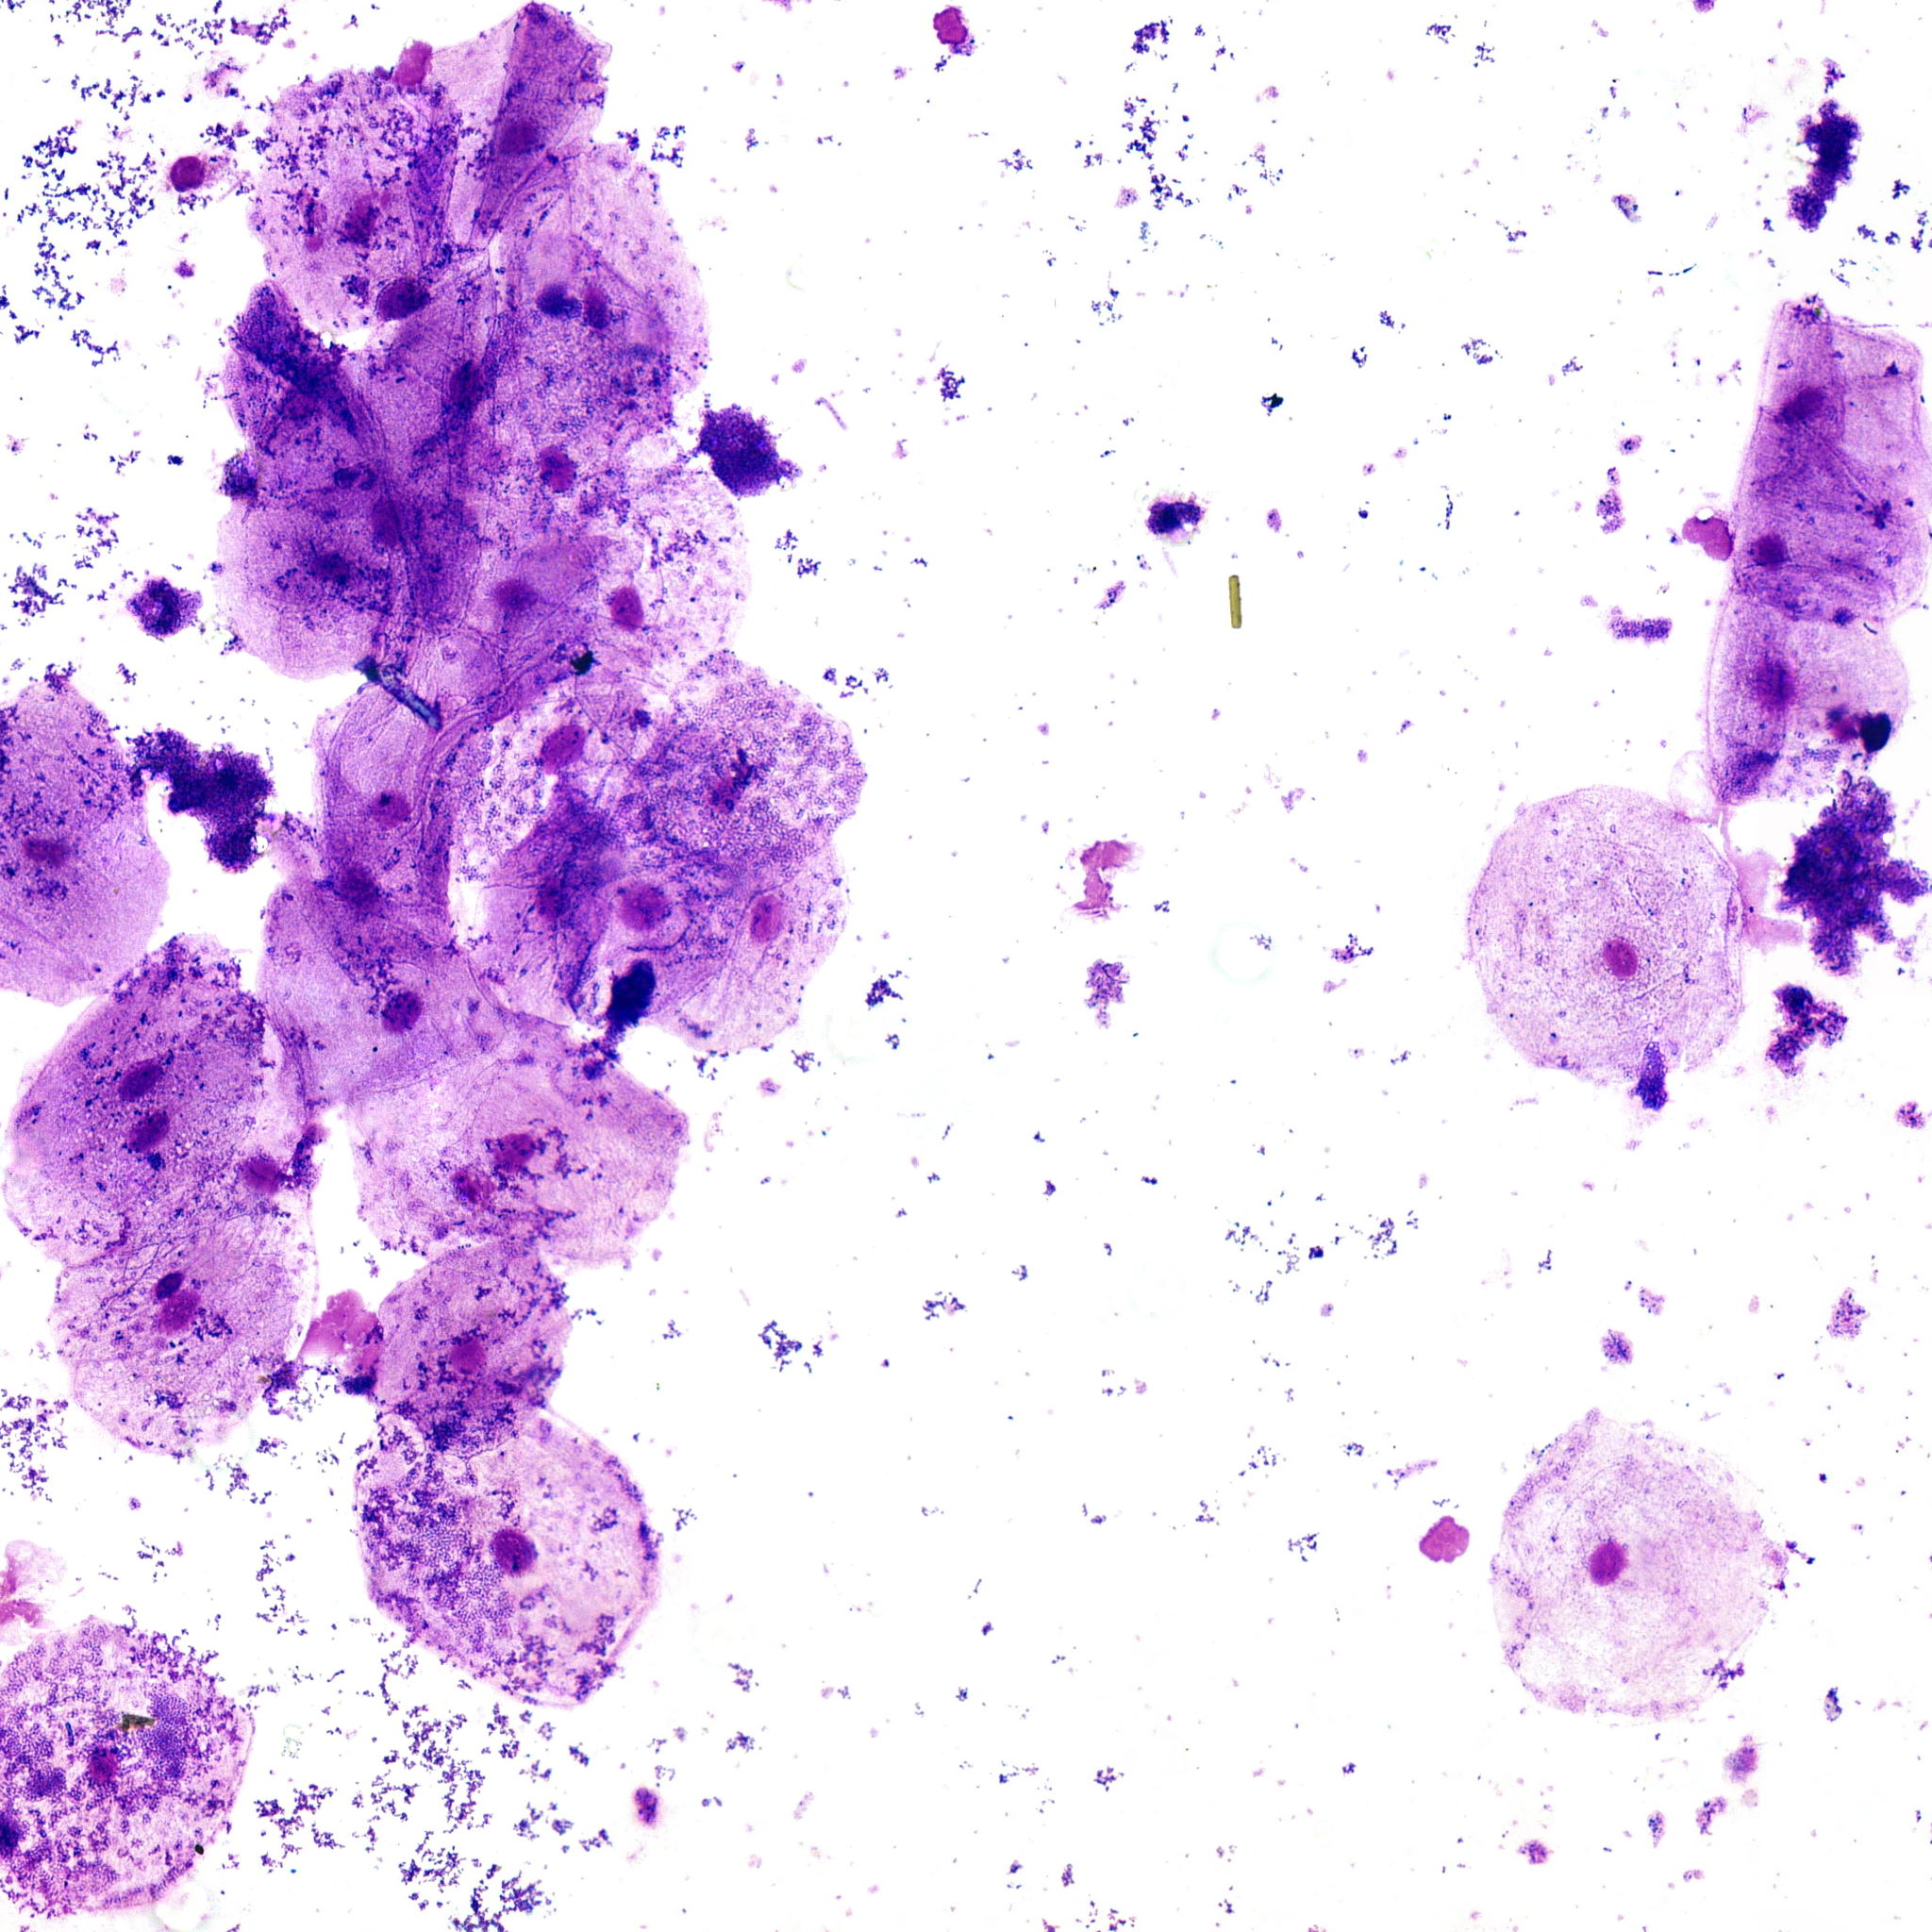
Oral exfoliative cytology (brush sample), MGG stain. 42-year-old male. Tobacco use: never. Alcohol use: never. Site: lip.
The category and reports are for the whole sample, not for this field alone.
The sample was graded category I on a scale from I to IV: benign squamous cells without atypia.
Patient's initial cytology report: Normal.
Review of this slide: NILM.
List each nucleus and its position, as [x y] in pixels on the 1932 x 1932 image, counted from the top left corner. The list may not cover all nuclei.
Nuclei: [516 138]; [560 299]; [404 301]; [597 307]; [1803 404]; [557 471]; [1772 551]; [331 567]; [516 596]; [628 609]; [1775 686]; [563 750]; [391 810]; [34 850]; [59 855]; [645 905]; [764 921]; [1620 961]; [404 1012]; [142 1083]; [513 1154]; [178 1313]; [466 1355]; [515 1554]; [1608 1564]; [102 1766]